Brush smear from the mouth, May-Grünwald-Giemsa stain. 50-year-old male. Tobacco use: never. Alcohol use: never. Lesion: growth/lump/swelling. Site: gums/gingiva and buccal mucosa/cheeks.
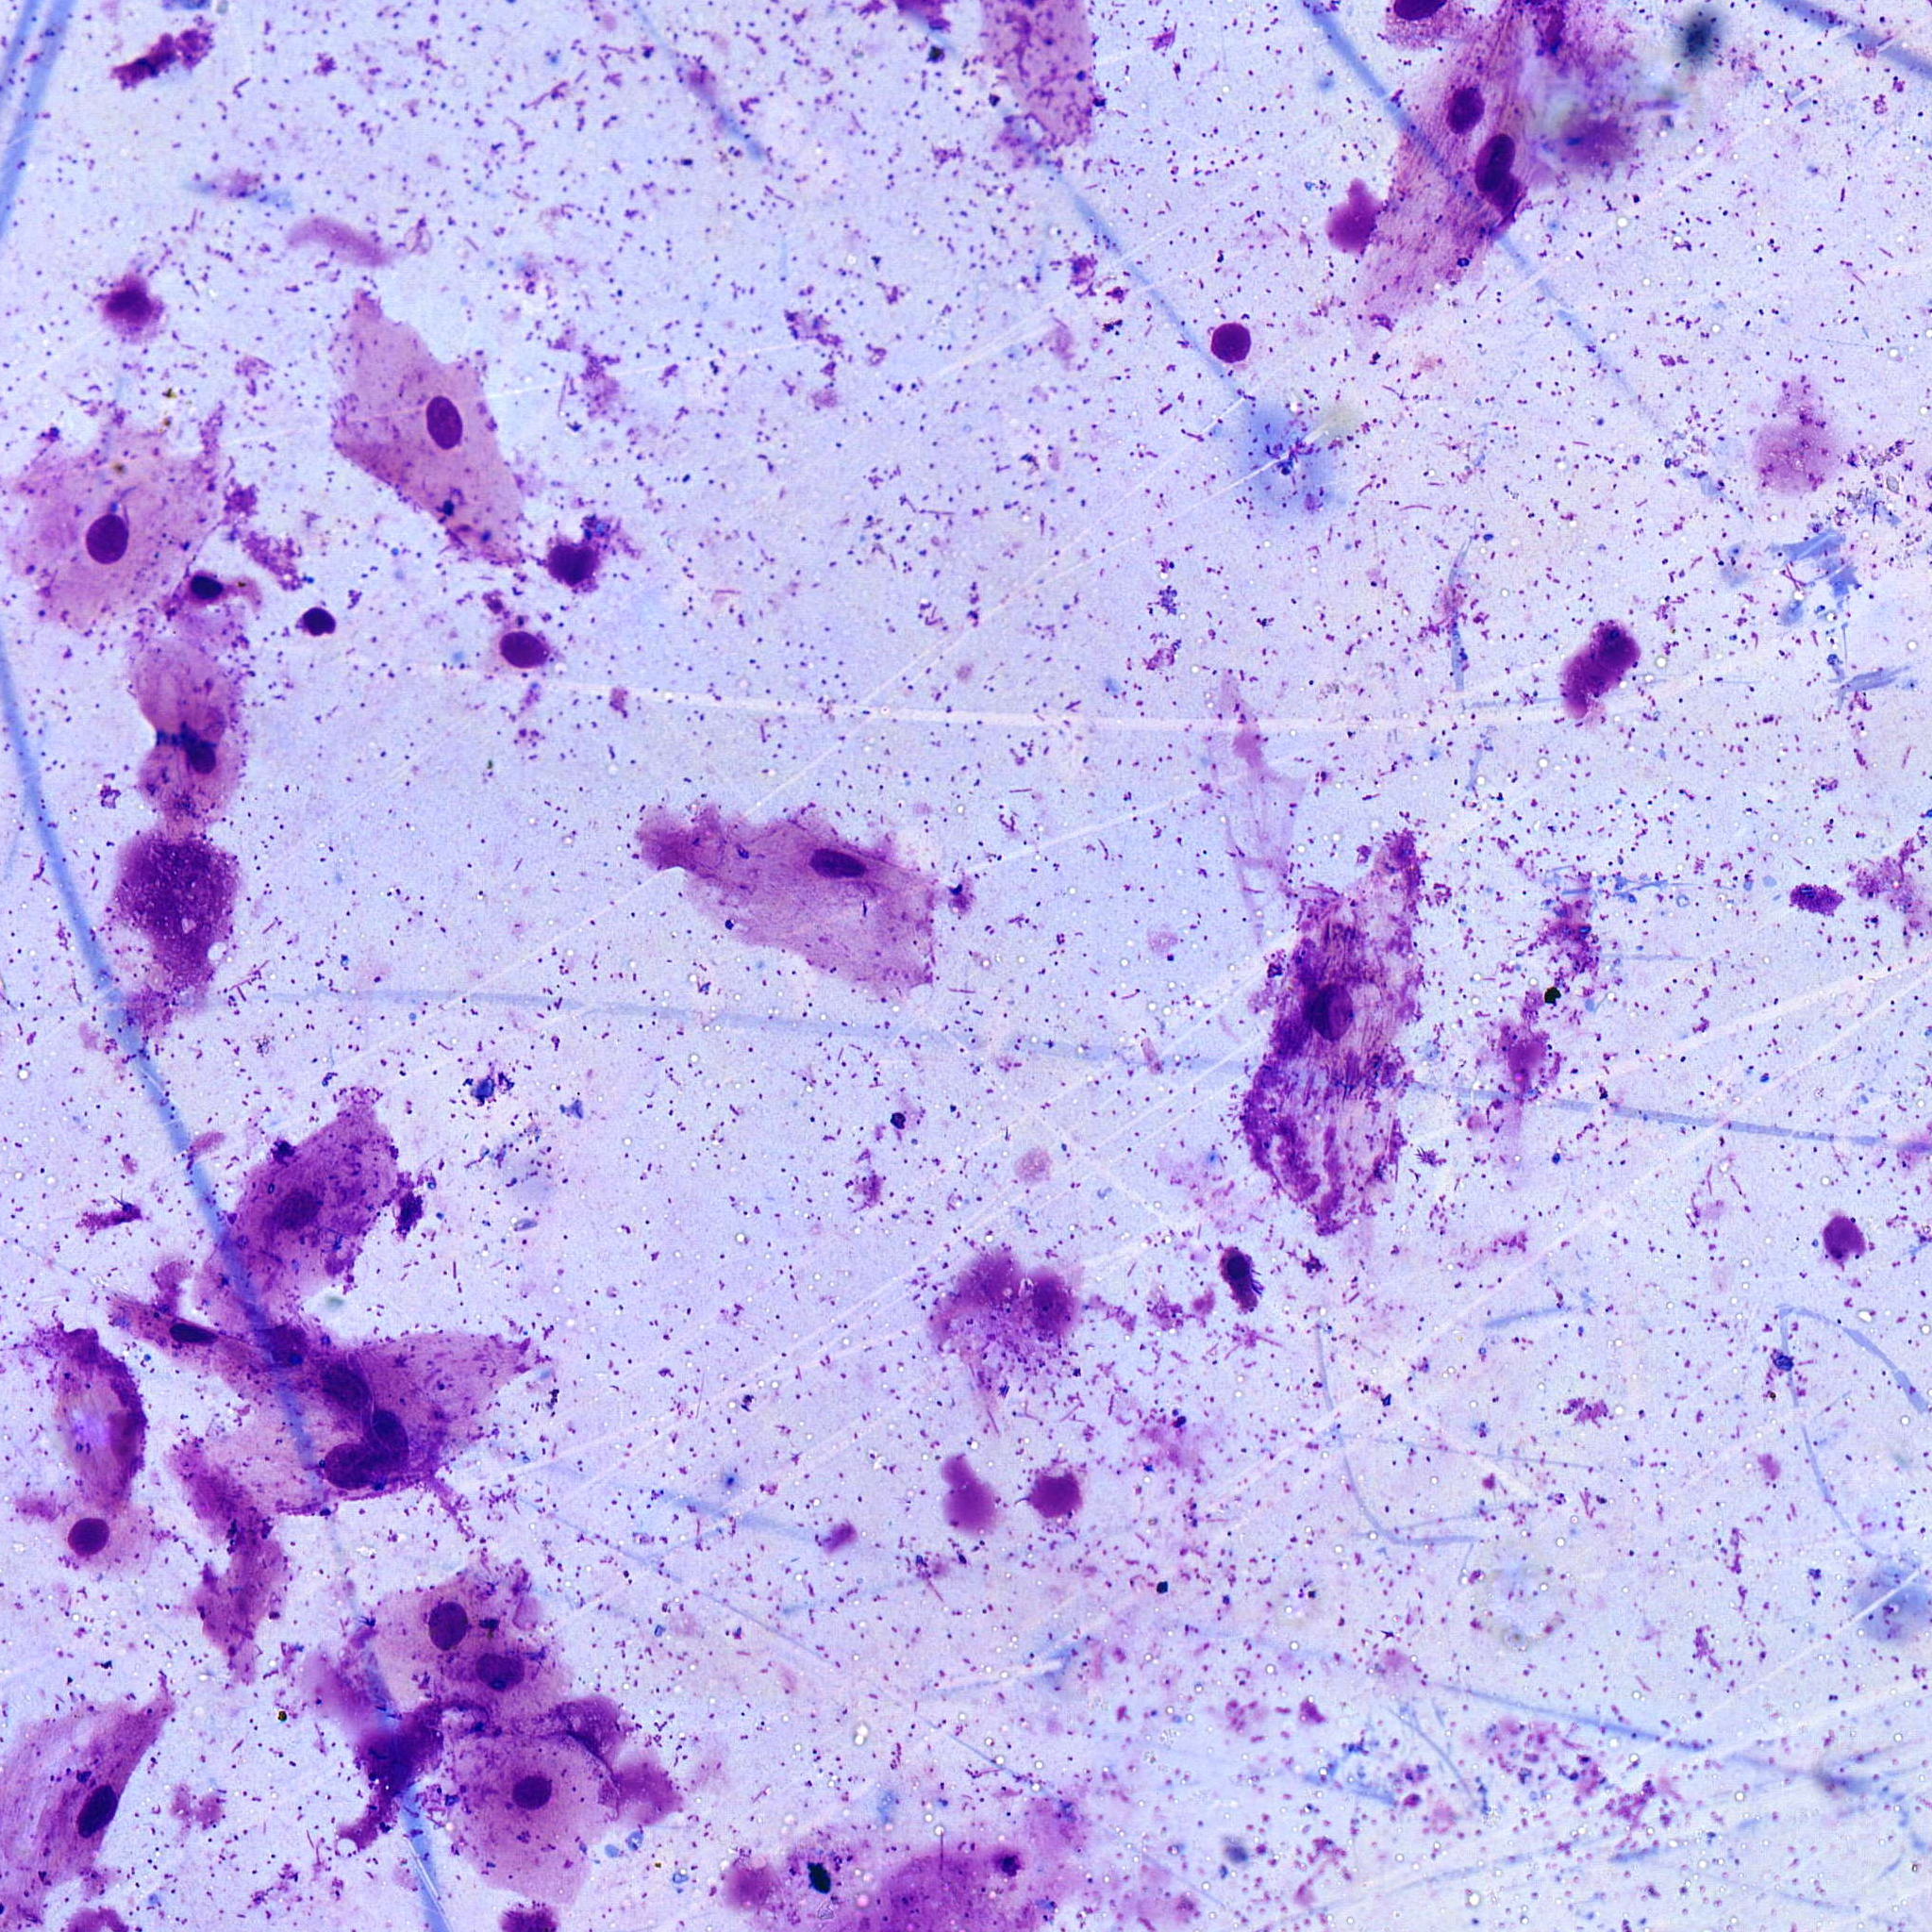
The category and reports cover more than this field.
Cytological category of the sample: IV of IV, malignant cells with marked atypia.
First report, for the patient: Squamous cell carcinoma.
Second report, for this slide: Atypical cells; SCC.
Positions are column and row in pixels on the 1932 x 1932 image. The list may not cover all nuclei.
Nuclei: column 1420, row 10; column 1466, row 111; column 1494, row 163; column 444, row 422; column 107, row 539; column 204, row 760; column 836, row 863; column 1332, row 1011; column 296, row 1210; column 347, row 1389; column 349, row 1466; column 89, row 1538; column 449, row 1625; column 501, row 1673; column 532, row 1792; column 98, row 1812